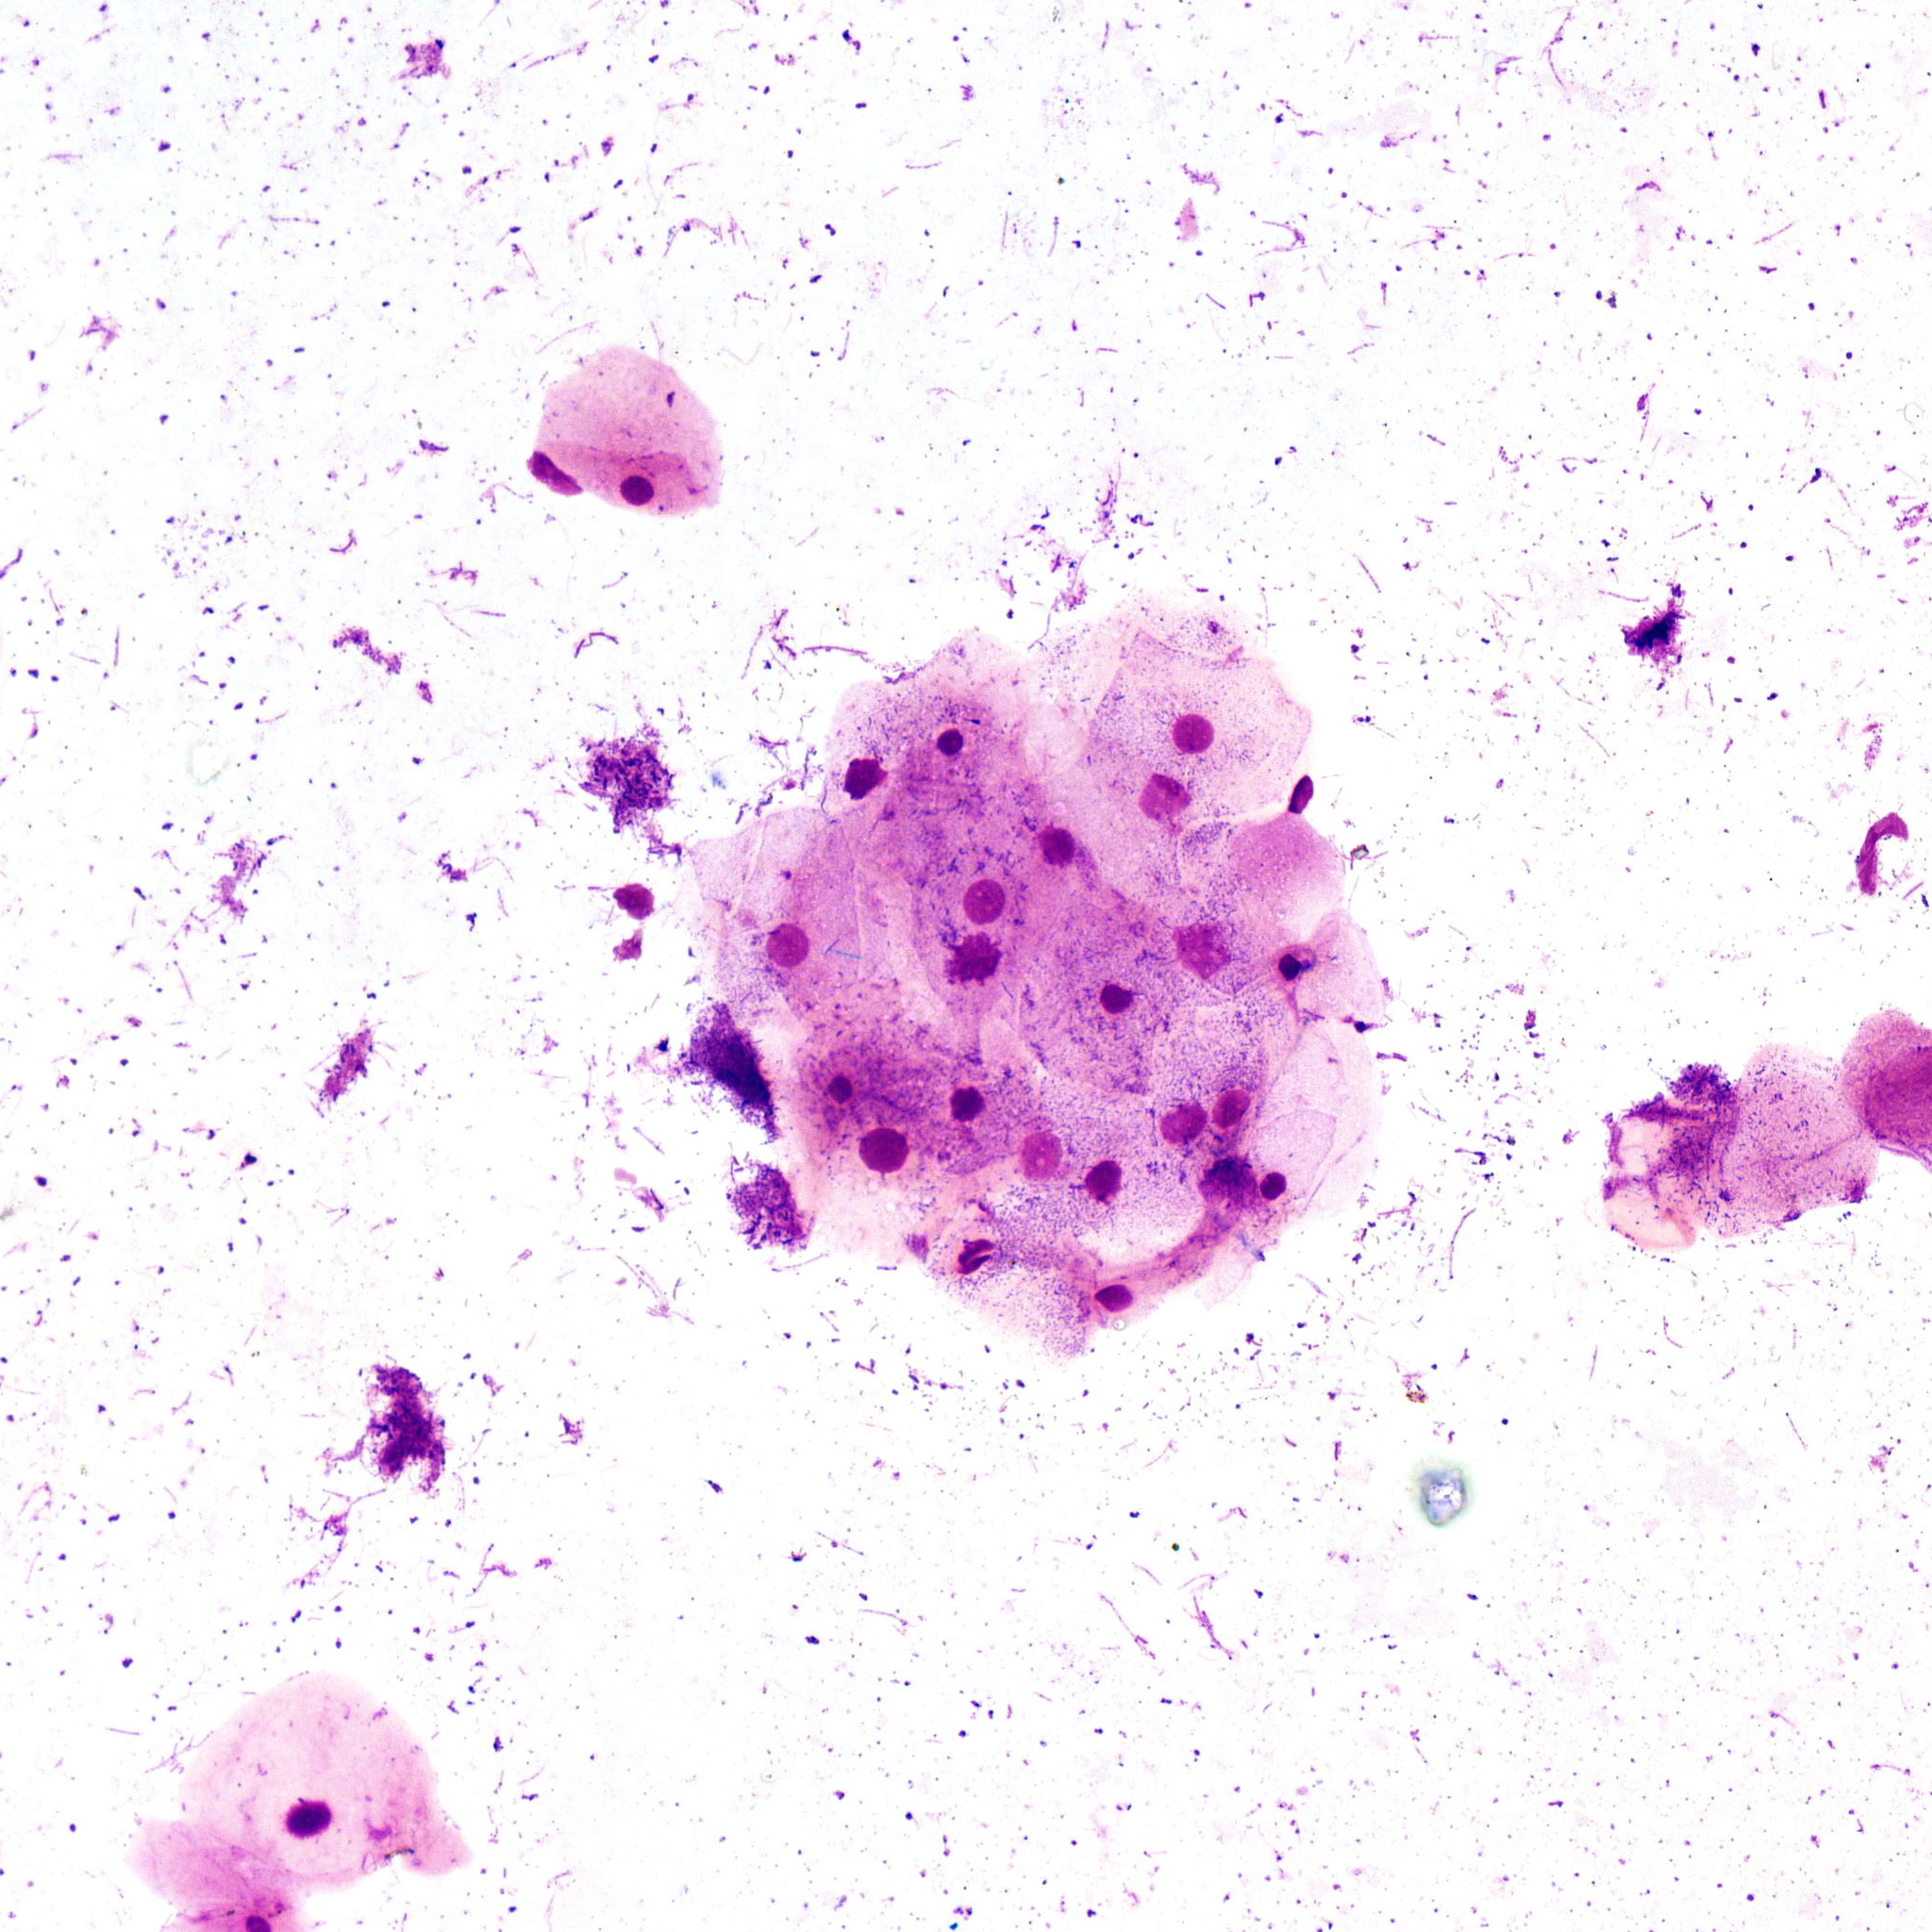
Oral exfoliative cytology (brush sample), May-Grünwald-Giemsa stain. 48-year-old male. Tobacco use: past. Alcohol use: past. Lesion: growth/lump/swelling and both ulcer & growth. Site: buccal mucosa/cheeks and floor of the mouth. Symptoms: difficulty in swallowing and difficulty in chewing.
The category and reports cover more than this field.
Cytological category of the sample: I of IV, benign squamous cells without atypia.
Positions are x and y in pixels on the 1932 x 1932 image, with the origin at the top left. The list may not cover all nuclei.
Nuclei: x=636, y=491; x=1191, y=733; x=949, y=741; x=865, y=779; x=983, y=901; x=787, y=945; x=1290, y=968; x=1117, y=999; x=841, y=1089; x=967, y=1104; x=1230, y=1108; x=1184, y=1123; x=883, y=1150; x=1041, y=1155; x=1274, y=1186; x=308, y=1818
First report, for the patient: Normal.
Second report, for this slide: Normal, poor quality.